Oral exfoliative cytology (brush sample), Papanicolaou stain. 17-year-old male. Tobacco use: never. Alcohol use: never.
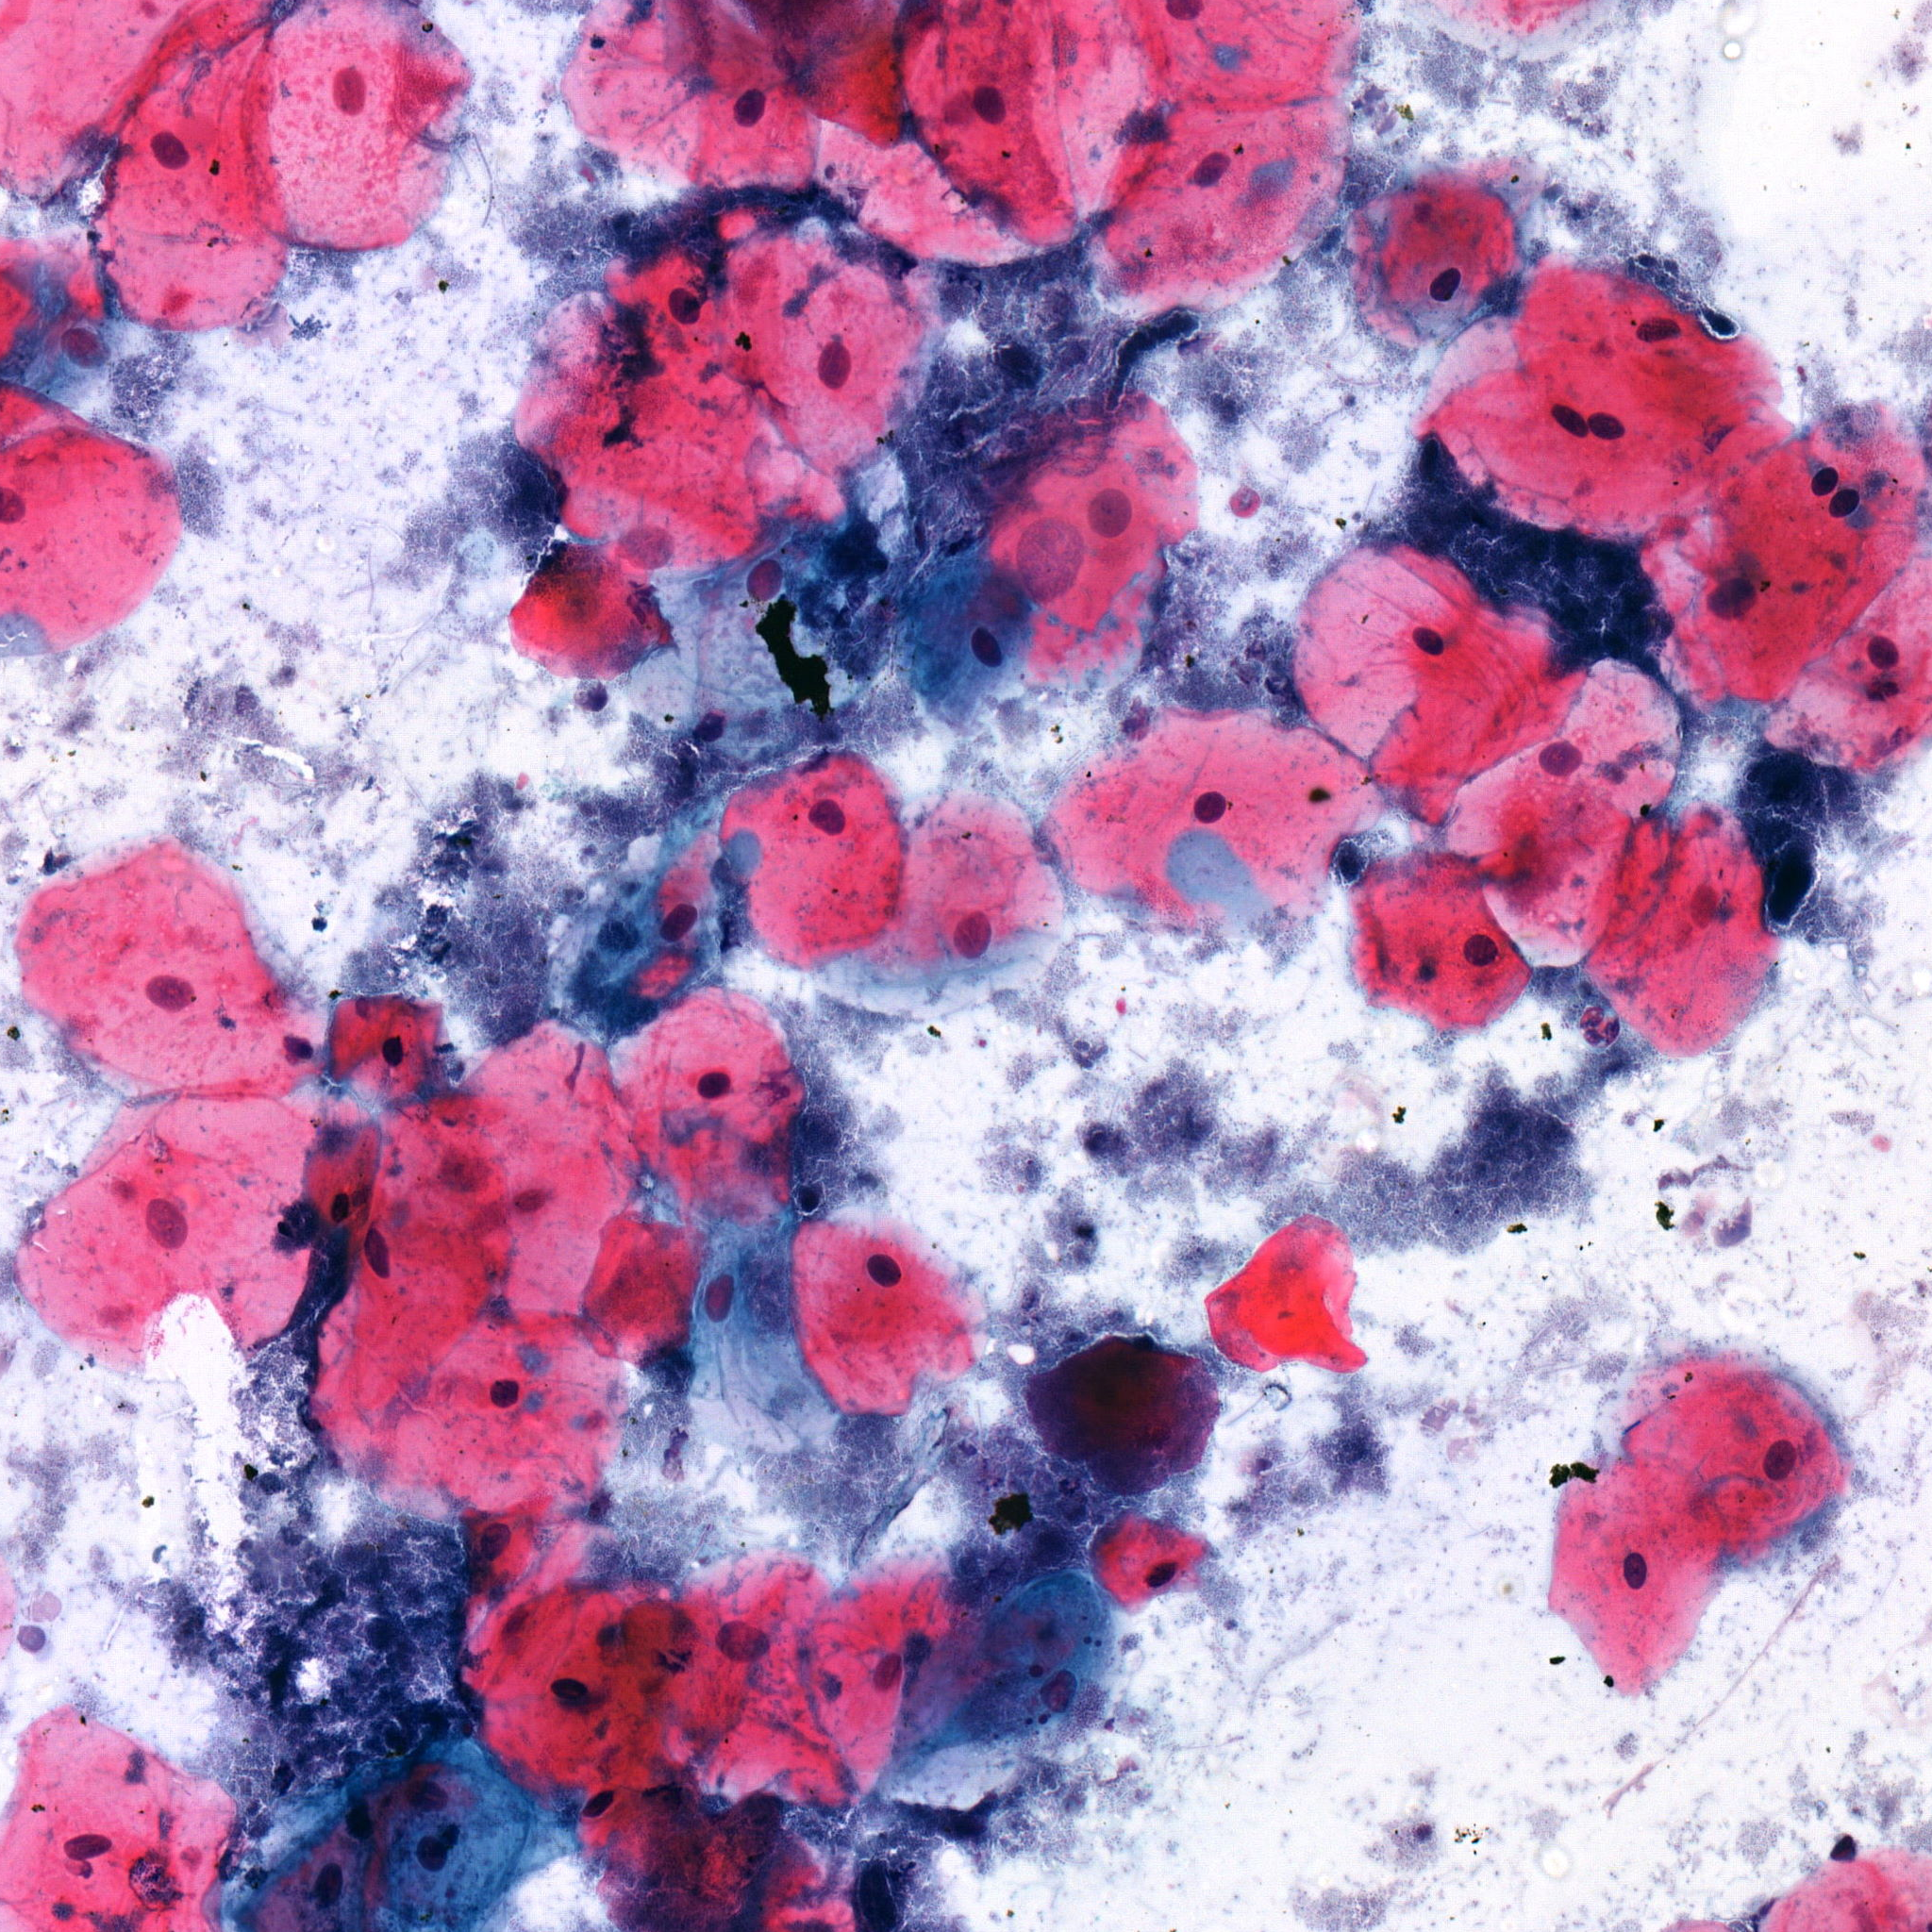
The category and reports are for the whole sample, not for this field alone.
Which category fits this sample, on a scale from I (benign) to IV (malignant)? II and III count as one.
Category I: normal or benign squamous epithelial cells, no cytological atypia.
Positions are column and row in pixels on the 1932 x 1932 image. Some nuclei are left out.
Nuclei: column 1185, row 10; column 348, row 92; column 991, row 105; column 750, row 108; column 170, row 151; column 1213, row 169; column 1445, row 285; column 685, row 306; column 1659, row 330; column 85, row 348; column 836, row 366; column 1569, row 421; column 1607, row 426; column 1825, row 482; column 1845, row 503; column 14, row 504; column 1111, row 512; column 645, row 547; column 1053, row 560; column 1732, row 598; column 1428, row 641; column 1884, row 652; column 1560, row 759; column 1209, row 808; column 826, row 818; column 1704, row 907; column 679, row 924; column 972, row 935; column 1480, row 951; column 170, row 995; column 393, row 1051; column 713, row 1085; column 531, row 1201; column 341, row 1209; column 167, row 1224; column 376, row 1252; column 884, row 1271; column 505, row 1394; column 1779, row 1460; column 496, row 1542; column 1635, row 1571; column 1161, row 1575; column 742, row 1642; column 887, row 1671; column 569, row 1689; column 1058, row 1692; column 427, row 1796; column 88, row 1847; column 433, row 1852; column 328, row 1887
Original report on the patient: Normal.
Later read of this slide: Normal.